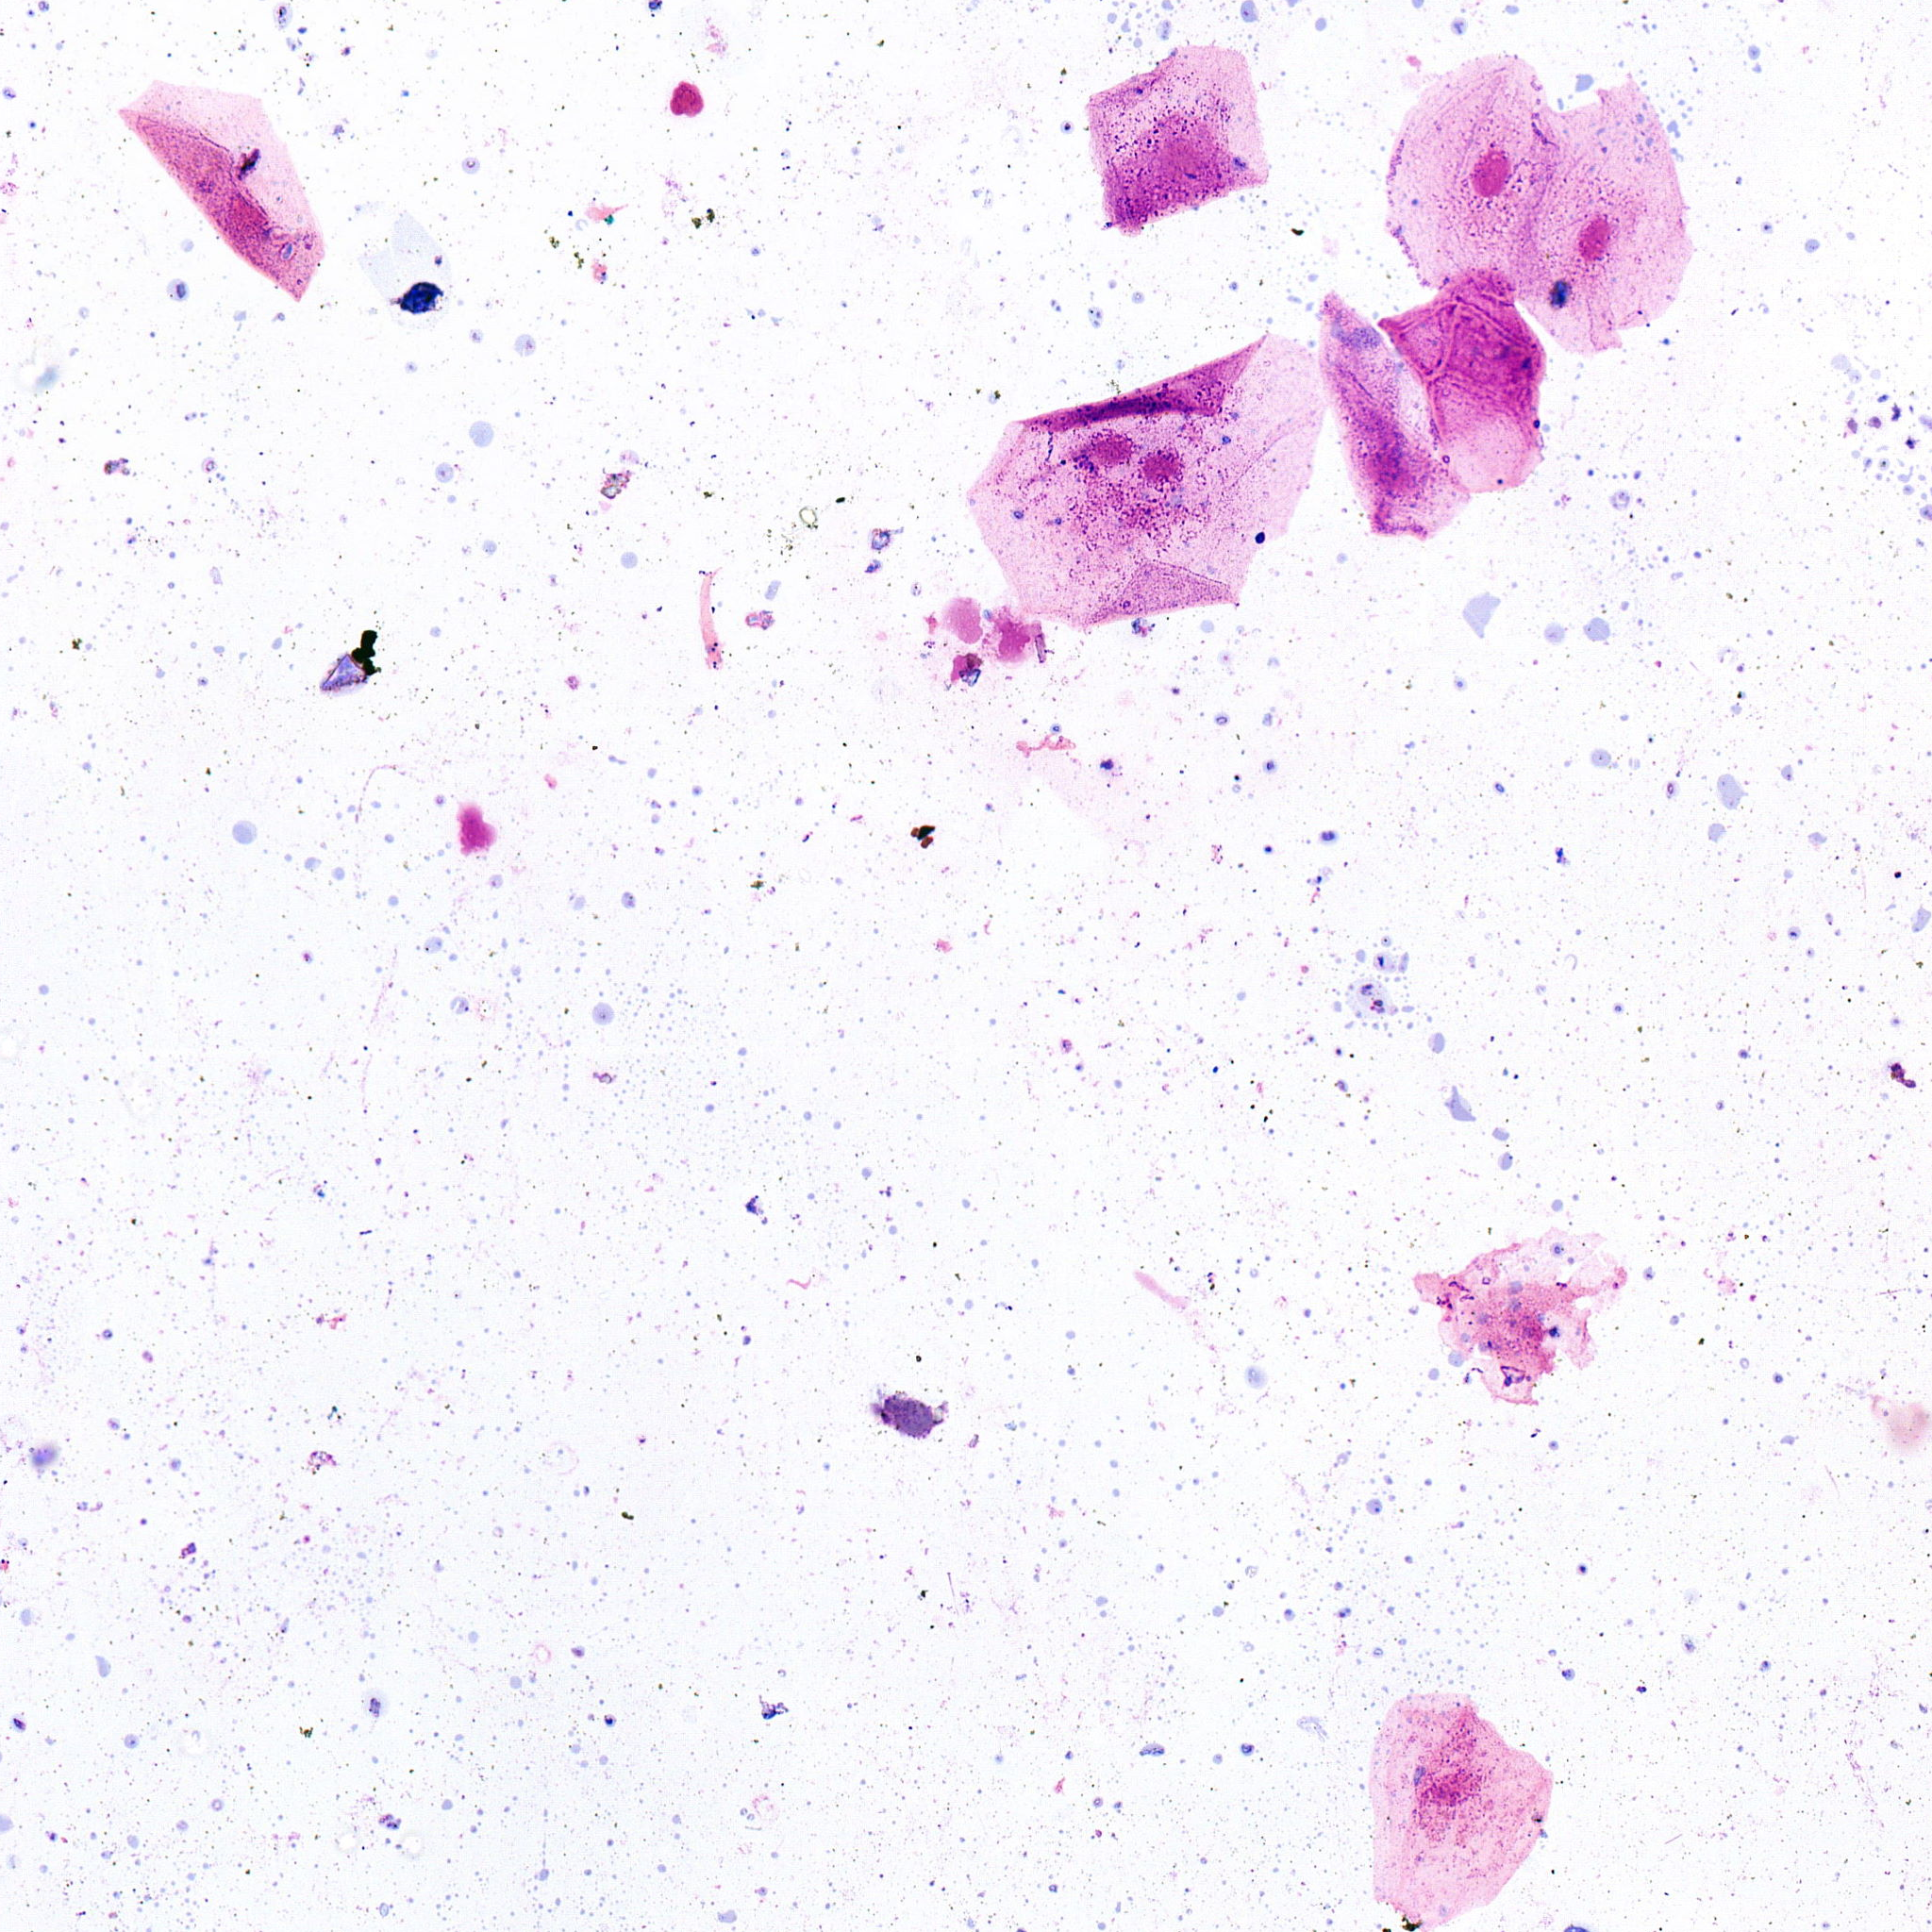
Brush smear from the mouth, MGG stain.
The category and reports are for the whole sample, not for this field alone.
Cytological category of the sample: I of IV, benign squamous cells without atypia.
Original report on the patient: Normal.
Later read of this slide: NILM.
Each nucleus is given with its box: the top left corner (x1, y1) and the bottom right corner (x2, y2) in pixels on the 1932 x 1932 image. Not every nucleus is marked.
Nuclei: x1=1473, y1=150, x2=1511, y2=199; x1=230, y1=197, x2=267, y2=238; x1=1579, y1=218, x2=1610, y2=265; x1=1089, y1=435, x2=1134, y2=468; x1=1141, y1=452, x2=1180, y2=481; x1=1423, y1=1770, x2=1479, y2=1804